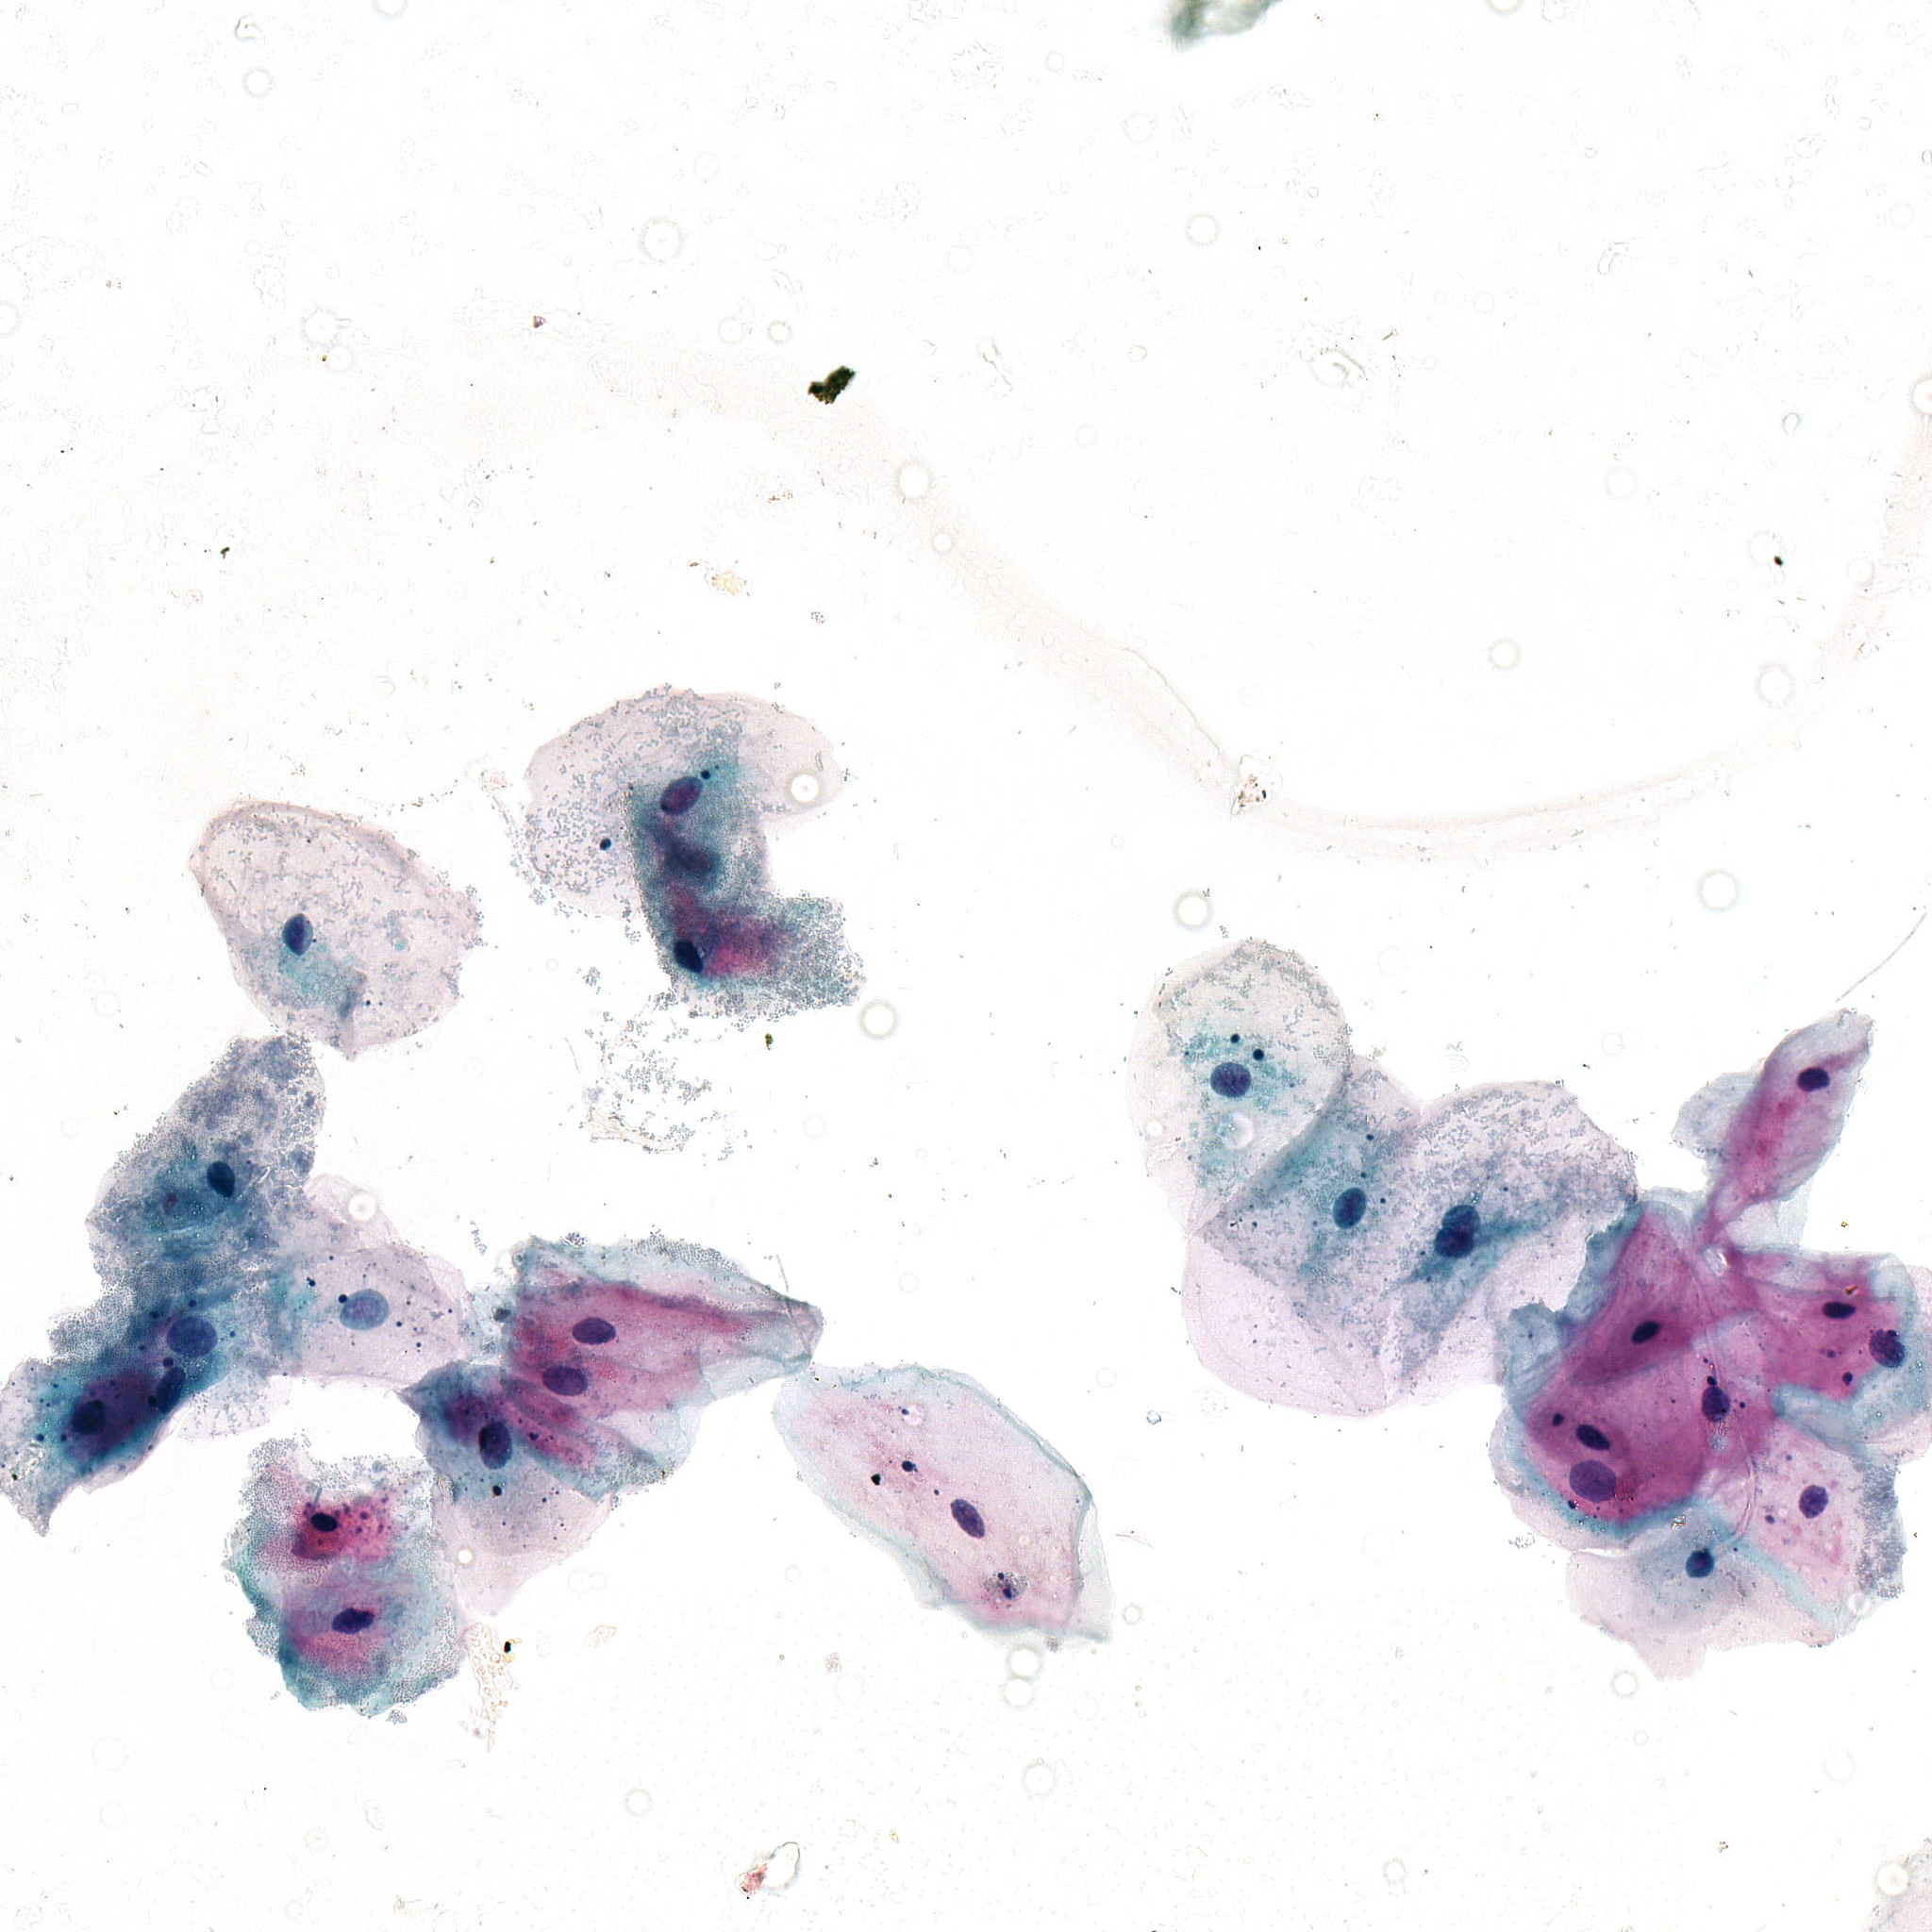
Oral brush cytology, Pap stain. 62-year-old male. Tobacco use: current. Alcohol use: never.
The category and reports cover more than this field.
Cytological category of the sample: I of IV, benign squamous cells without atypia.
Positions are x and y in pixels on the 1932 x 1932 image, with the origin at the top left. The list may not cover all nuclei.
Nuclei: x=680, y=797; x=298, y=934; x=688, y=956; x=1813, y=1080; x=1231, y=1080; x=221, y=1179; x=1349, y=1208; x=1461, y=1221; x=1455, y=1243; x=365, y=1309; x=1839, y=1310; x=594, y=1331; x=1645, y=1332; x=192, y=1337; x=1887, y=1350; x=565, y=1382; x=172, y=1389; x=1716, y=1404; x=89, y=1417; x=1593, y=1437; x=496, y=1446; x=1592, y=1482; x=1813, y=1502; x=968, y=1518; x=325, y=1522; x=1699, y=1564; x=353, y=1621
Original report on the patient: Normal.
Later read of this slide: NILM.